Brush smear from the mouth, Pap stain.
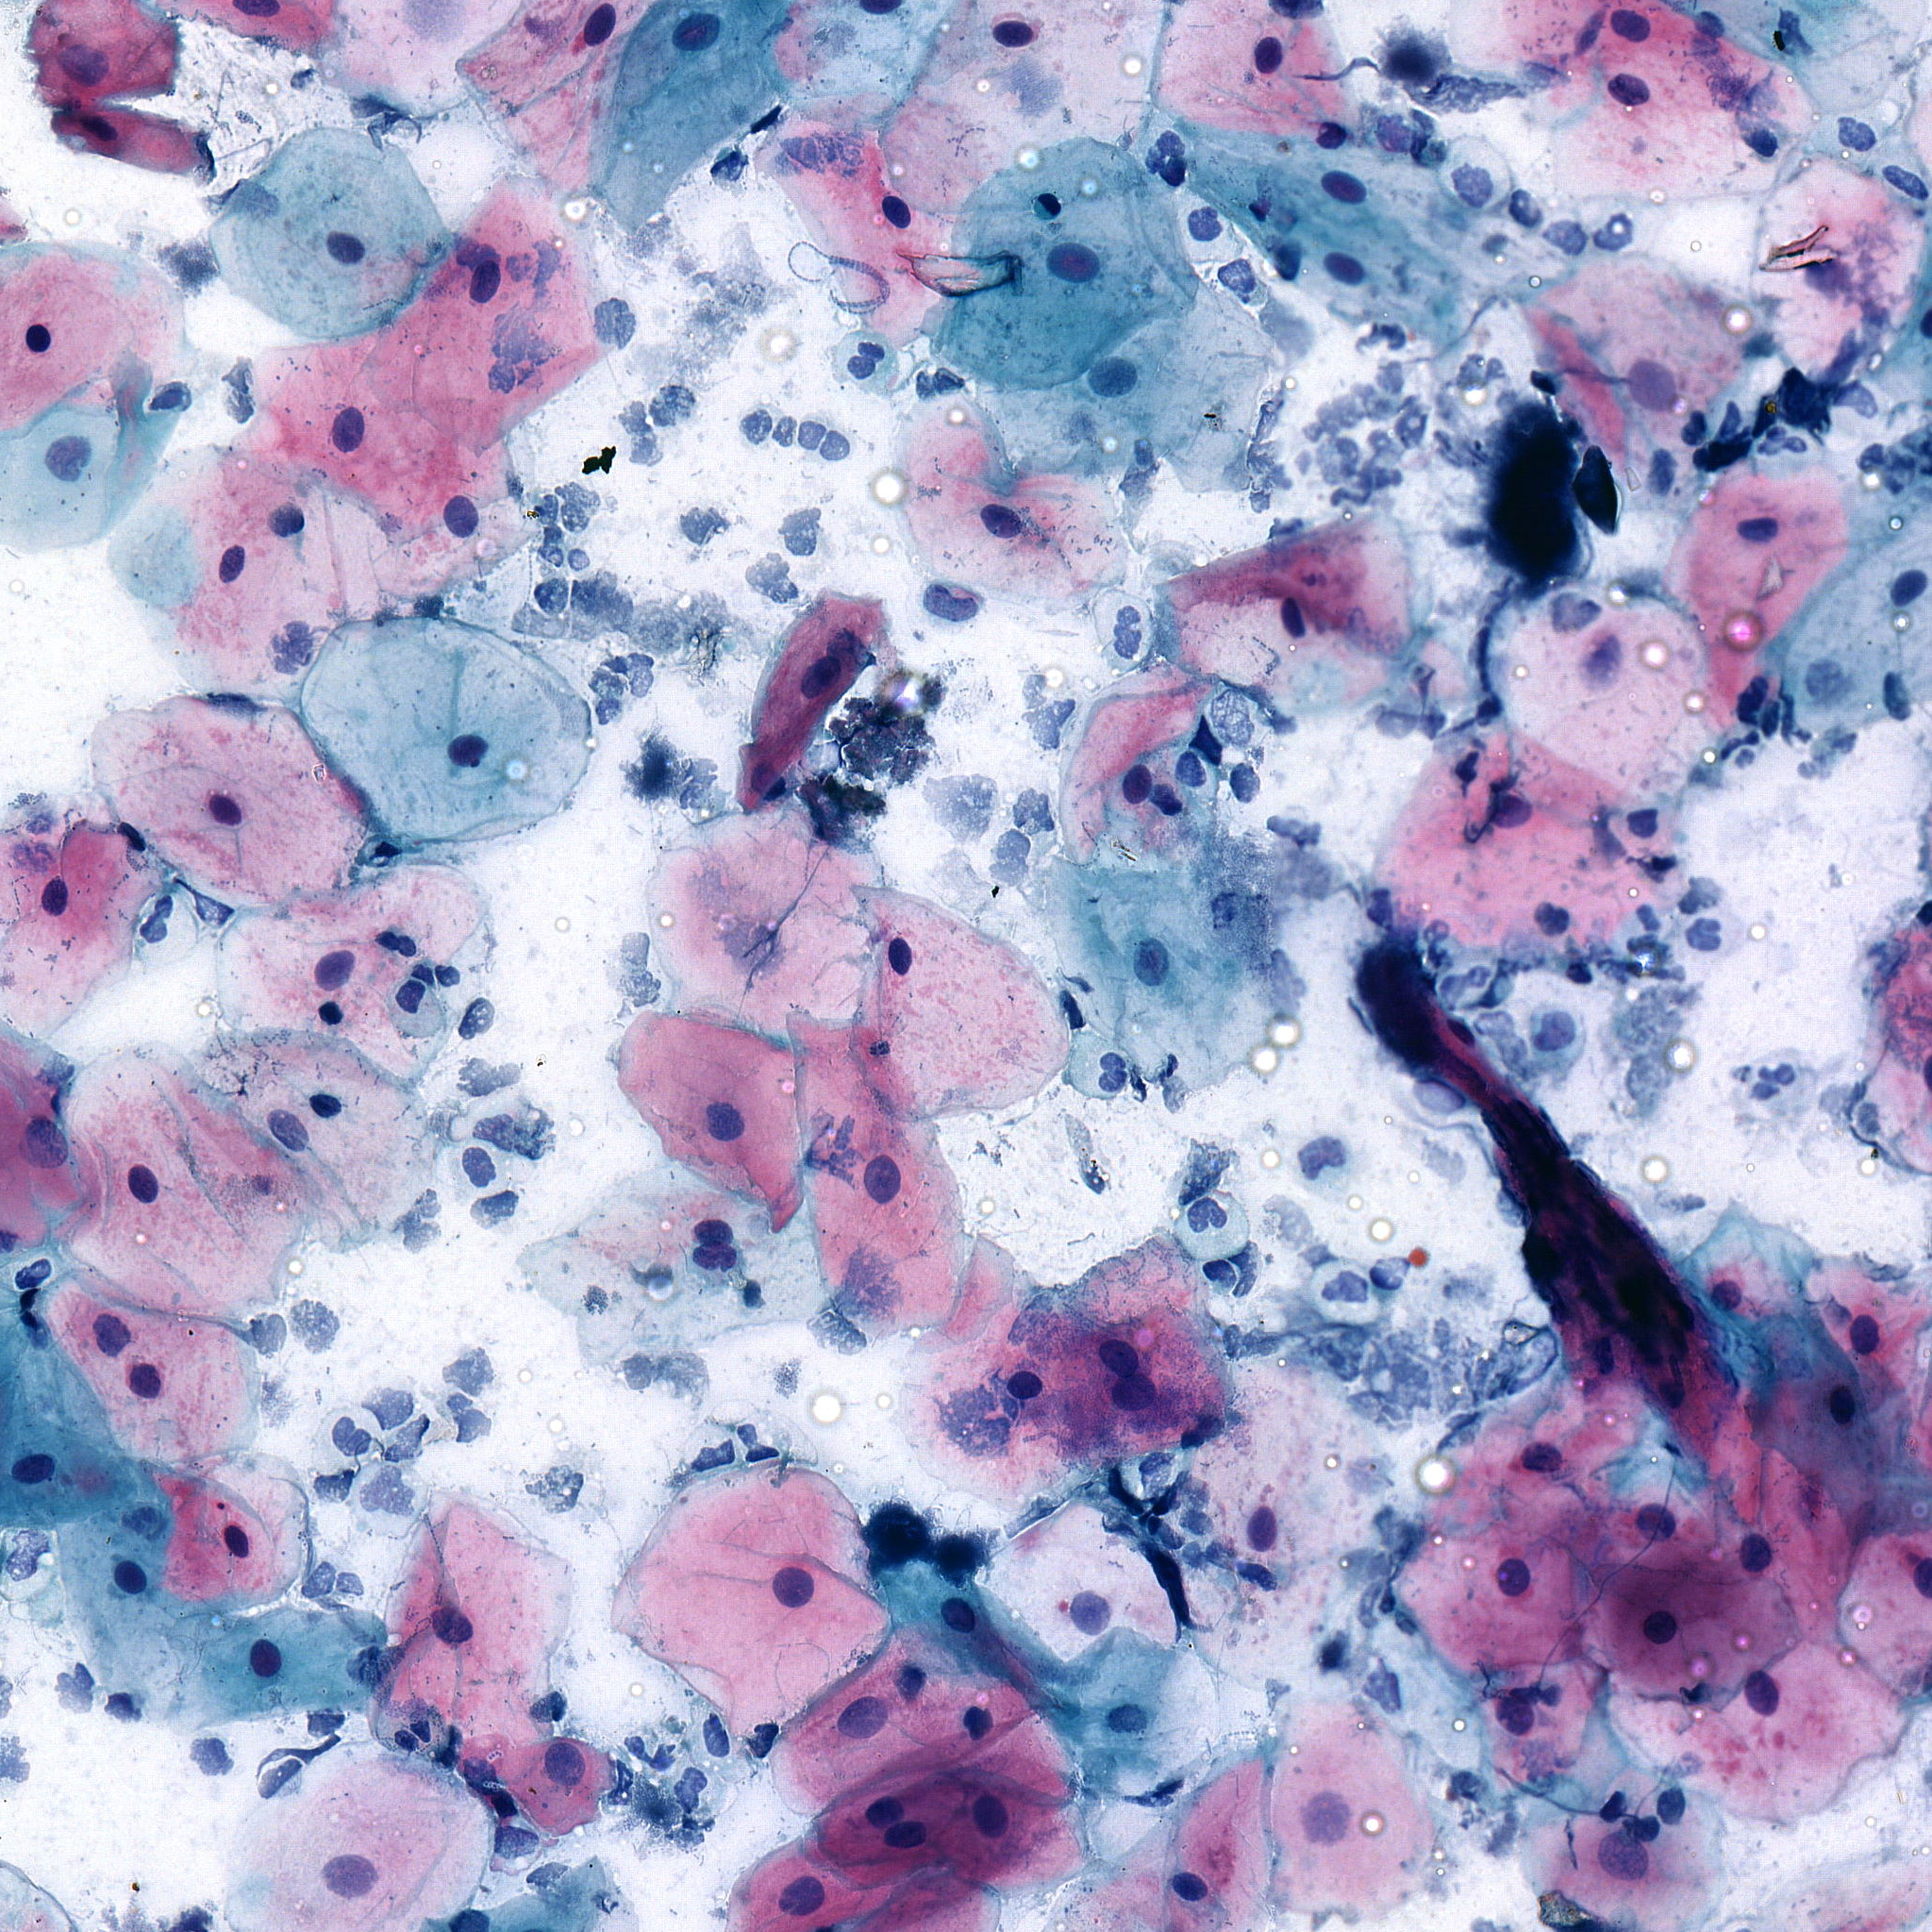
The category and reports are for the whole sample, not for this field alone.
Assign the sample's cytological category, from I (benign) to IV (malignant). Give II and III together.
Category II or III: changes from mild to suspicious, short of a definite malignant diagnosis.
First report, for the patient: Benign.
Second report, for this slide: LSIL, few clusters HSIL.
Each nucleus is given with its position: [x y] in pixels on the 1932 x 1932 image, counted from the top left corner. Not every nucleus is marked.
Nuclei: [881 7]; [256 8]; [1297 10]; [599 24]; [1630 25]; [696 32]; [1013 34]; [1268 55]; [83 64]; [1628 90]; [99 128]; [1761 143]; [1343 187]; [896 212]; [345 247]; [1073 262]; [1343 268]; [485 281]; [38 338]; [1112 376]; [1651 385]; [167 399]; [348 429]; [70 458]; [1662 471]; [461 516]; [286 520]; [1001 521]; [1757 529]; [232 564]; [1908 588]; [1293 617]; [1604 660]; [821 676]; [467 750]; [225 809]; [1512 810]; [54 896]; [1924 912]; [1555 921]; [900 955]; [1151 962]; [335 970]; [725 1121]; [287 1130]; [45 1142]; [882 1179]; [142 1184]; [1726 1296]; [1864 1334]; [111 1335]; [1118 1358]; [145 1381]; [1024 1385]; [1133 1392]; [1842 1405]; [1541 1457]; [33 1468]; [1656 1521]; [1262 1529]; [236 1541]; [1756 1552]; [1513 1577]; [131 1578]; [1922 1578]; [792 1587]; [1090 1613]; [958 1615]; [452 1624]; [1660 1627]; [266 1657]; [1761 1692]; [1515 1715]; [862 1717]; [1126 1718]; [565 1763]; [884 1812]; [990 1815]; [1325 1818]; [905 1834]; [1623 1854]; [350 1876]; [1189 1886]; [801 1895]